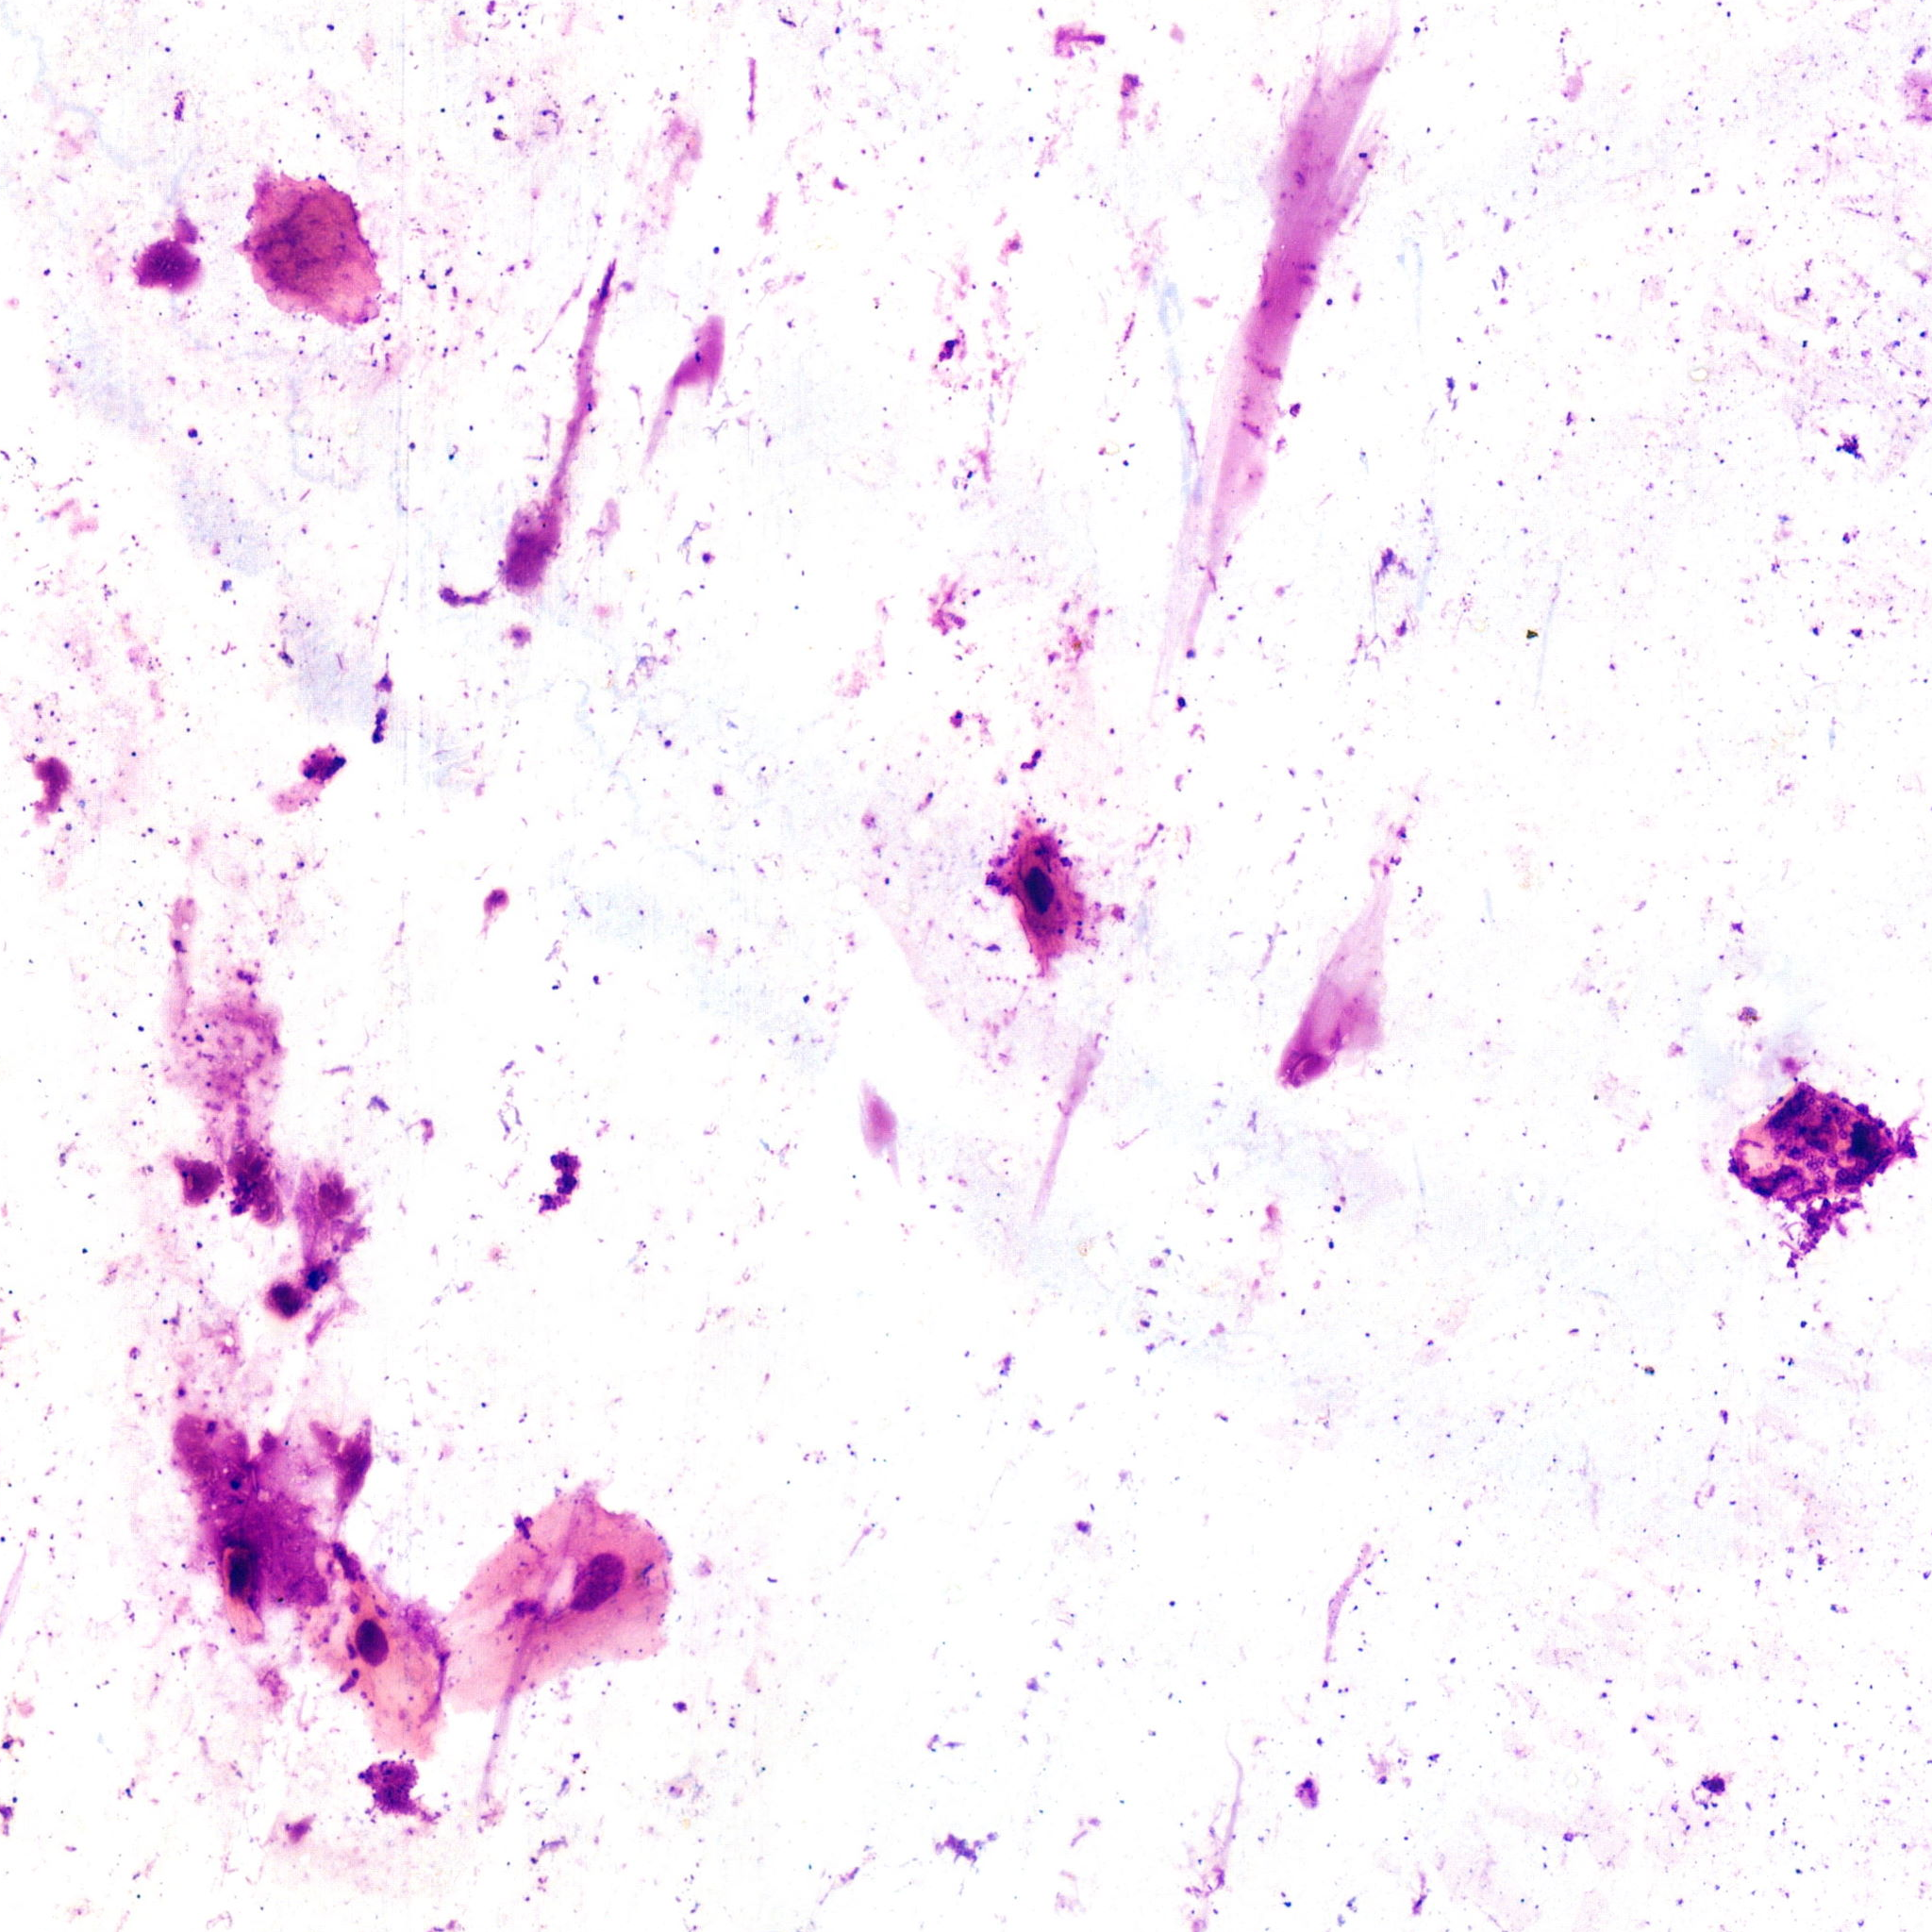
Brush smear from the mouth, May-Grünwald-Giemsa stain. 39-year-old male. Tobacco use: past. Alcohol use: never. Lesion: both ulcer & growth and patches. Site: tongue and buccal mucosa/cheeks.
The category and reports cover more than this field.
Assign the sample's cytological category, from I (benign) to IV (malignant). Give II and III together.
Category IV: malignant cells.
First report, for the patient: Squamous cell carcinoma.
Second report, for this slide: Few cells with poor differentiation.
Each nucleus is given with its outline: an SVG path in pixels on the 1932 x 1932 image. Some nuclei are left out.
Cell nucleus at d="M1022 877V881H1025L1027 884L1035 913L1042 914L1046 912L1051 908L1052 902L1055 901V887L1048 873L1042 872L1037 867H1031Z"
Cell nucleus at d="M569 1605L574 1609H593L618 1591L624 1580L625 1565L623 1558L611 1553H600L593 1556L587 1564L577 1565L574 1581V1596Z"
Cell nucleus at d="M357 1627L356 1648L359 1656L366 1662L371 1665H377L385 1659L388 1652L387 1639L380 1626L374 1620L364 1619Z"